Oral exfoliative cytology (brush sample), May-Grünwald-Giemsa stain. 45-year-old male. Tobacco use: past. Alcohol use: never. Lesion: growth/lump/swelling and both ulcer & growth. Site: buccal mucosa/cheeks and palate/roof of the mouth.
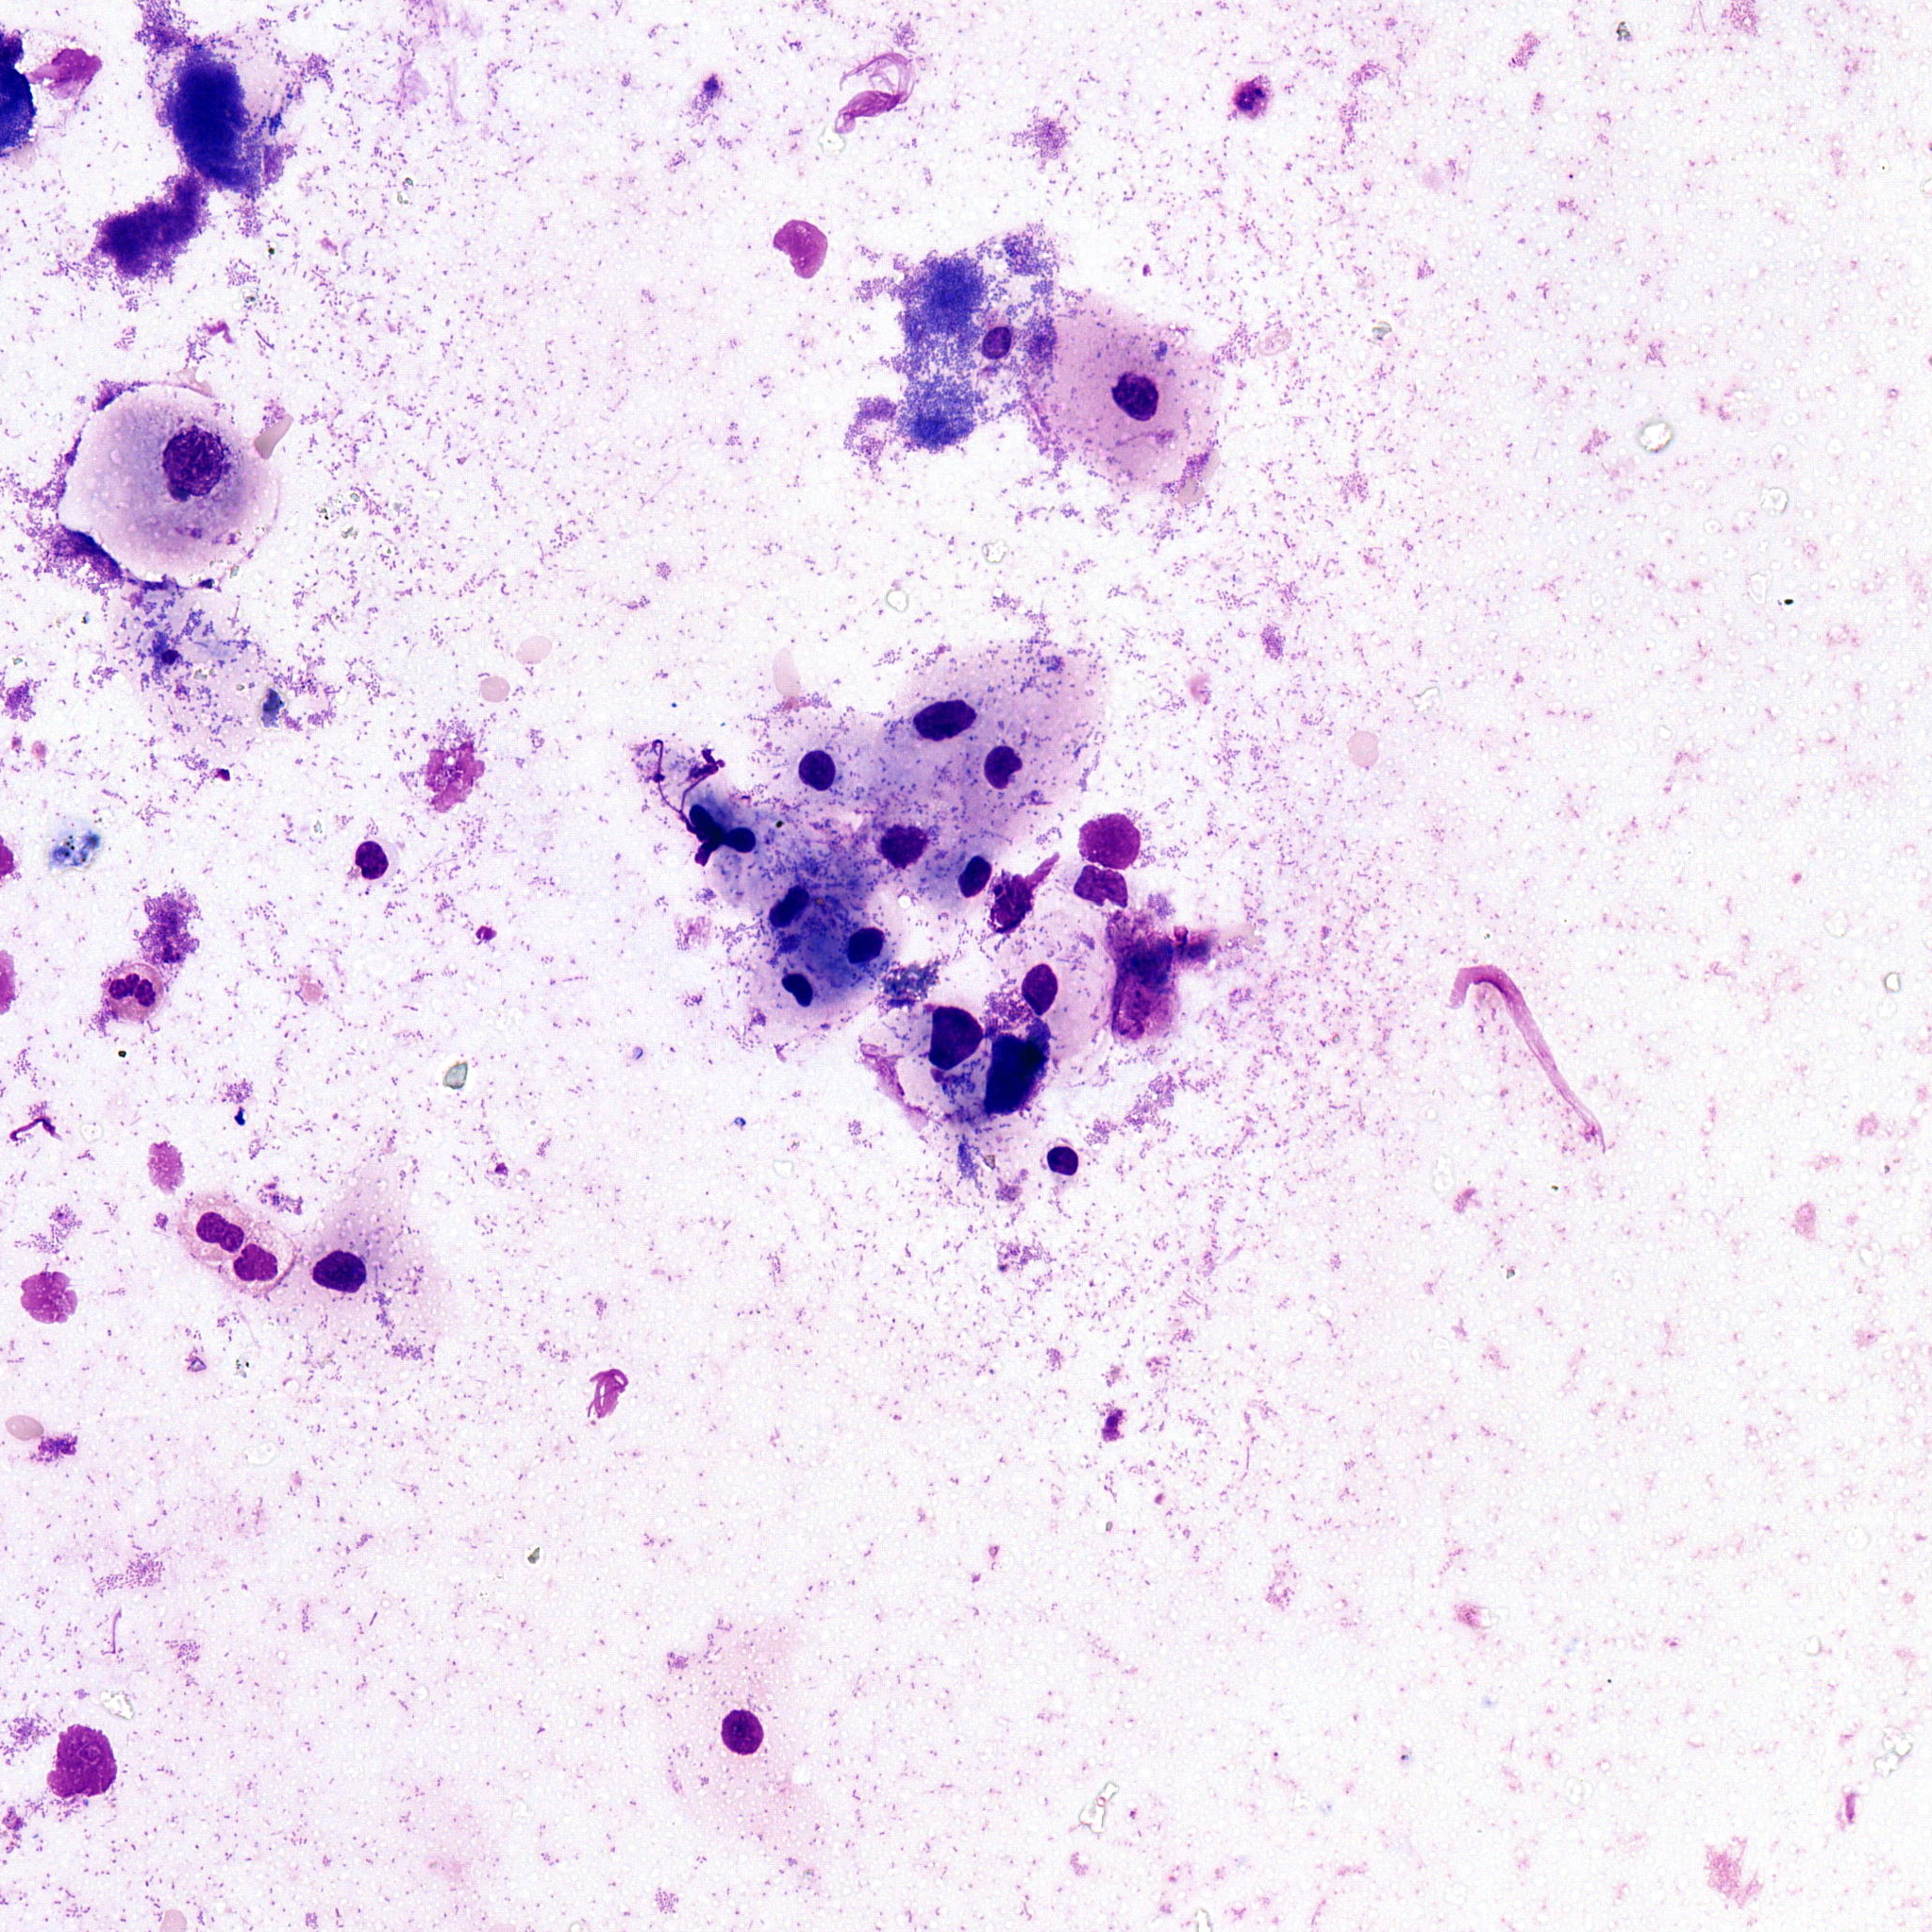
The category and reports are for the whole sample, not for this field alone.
The sample was graded category II or III on a scale from I to IV: changes from mild to suspicious, short of a definite malignant diagnosis.
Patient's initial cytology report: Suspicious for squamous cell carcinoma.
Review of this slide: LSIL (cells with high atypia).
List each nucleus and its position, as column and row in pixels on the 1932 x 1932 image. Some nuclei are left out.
Nuclei: column 997, row 341; column 1134, row 396; column 196, row 463; column 944, row 720; column 1003, row 766; column 816, row 770; column 903, row 846; column 974, row 876; column 790, row 906; column 863, row 947; column 799, row 989; column 1040, row 989; column 1063, row 1160; column 340, row 1271; column 741, row 1732